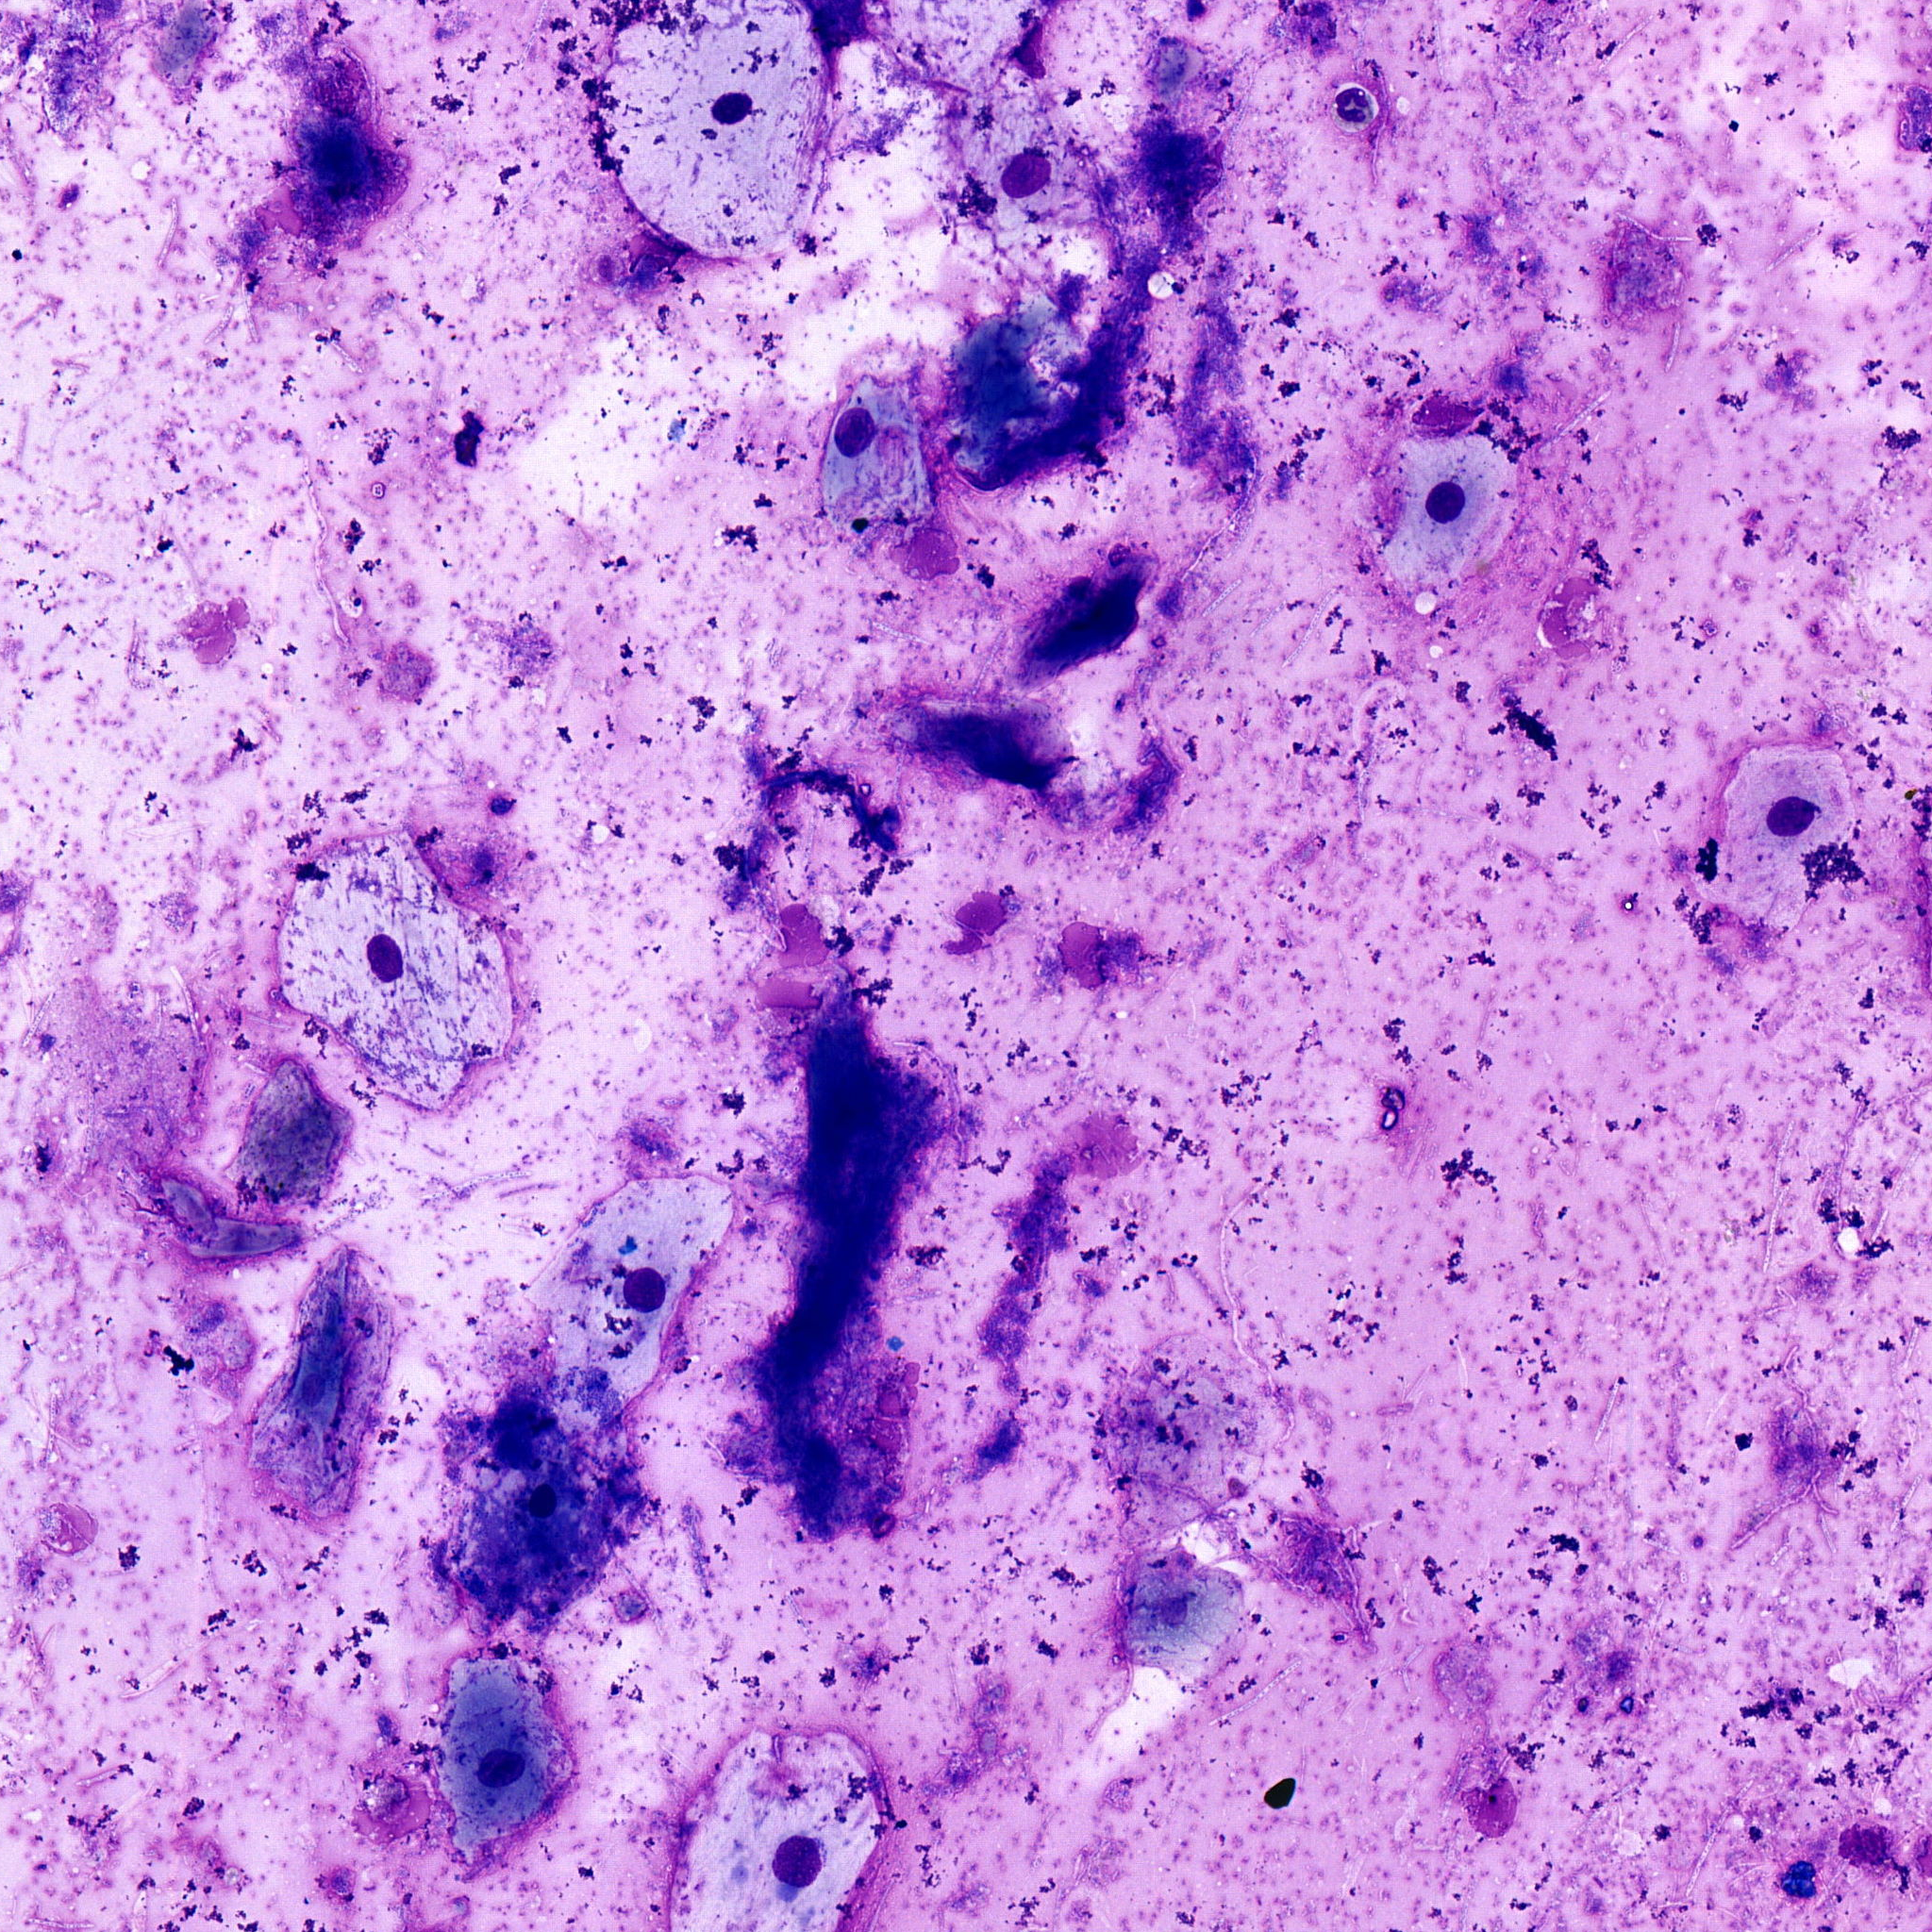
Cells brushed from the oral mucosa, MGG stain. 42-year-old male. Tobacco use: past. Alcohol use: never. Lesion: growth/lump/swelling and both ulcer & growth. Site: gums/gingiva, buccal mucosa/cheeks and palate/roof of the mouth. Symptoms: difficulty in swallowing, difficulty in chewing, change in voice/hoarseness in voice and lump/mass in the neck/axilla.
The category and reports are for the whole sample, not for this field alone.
Sample category II or III (scale I to IV): mild changes up to atypical or suspicious cells, not definitely malignant.
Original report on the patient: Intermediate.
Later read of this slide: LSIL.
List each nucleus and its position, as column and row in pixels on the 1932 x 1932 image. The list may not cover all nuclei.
Nuclei: column 731, row 108; column 855, row 433; column 1445, row 502; column 1793, row 816; column 384, row 958; column 644, row 1289; column 314, row 1391; column 1174, row 1611; column 500, row 1767; column 797, row 1860